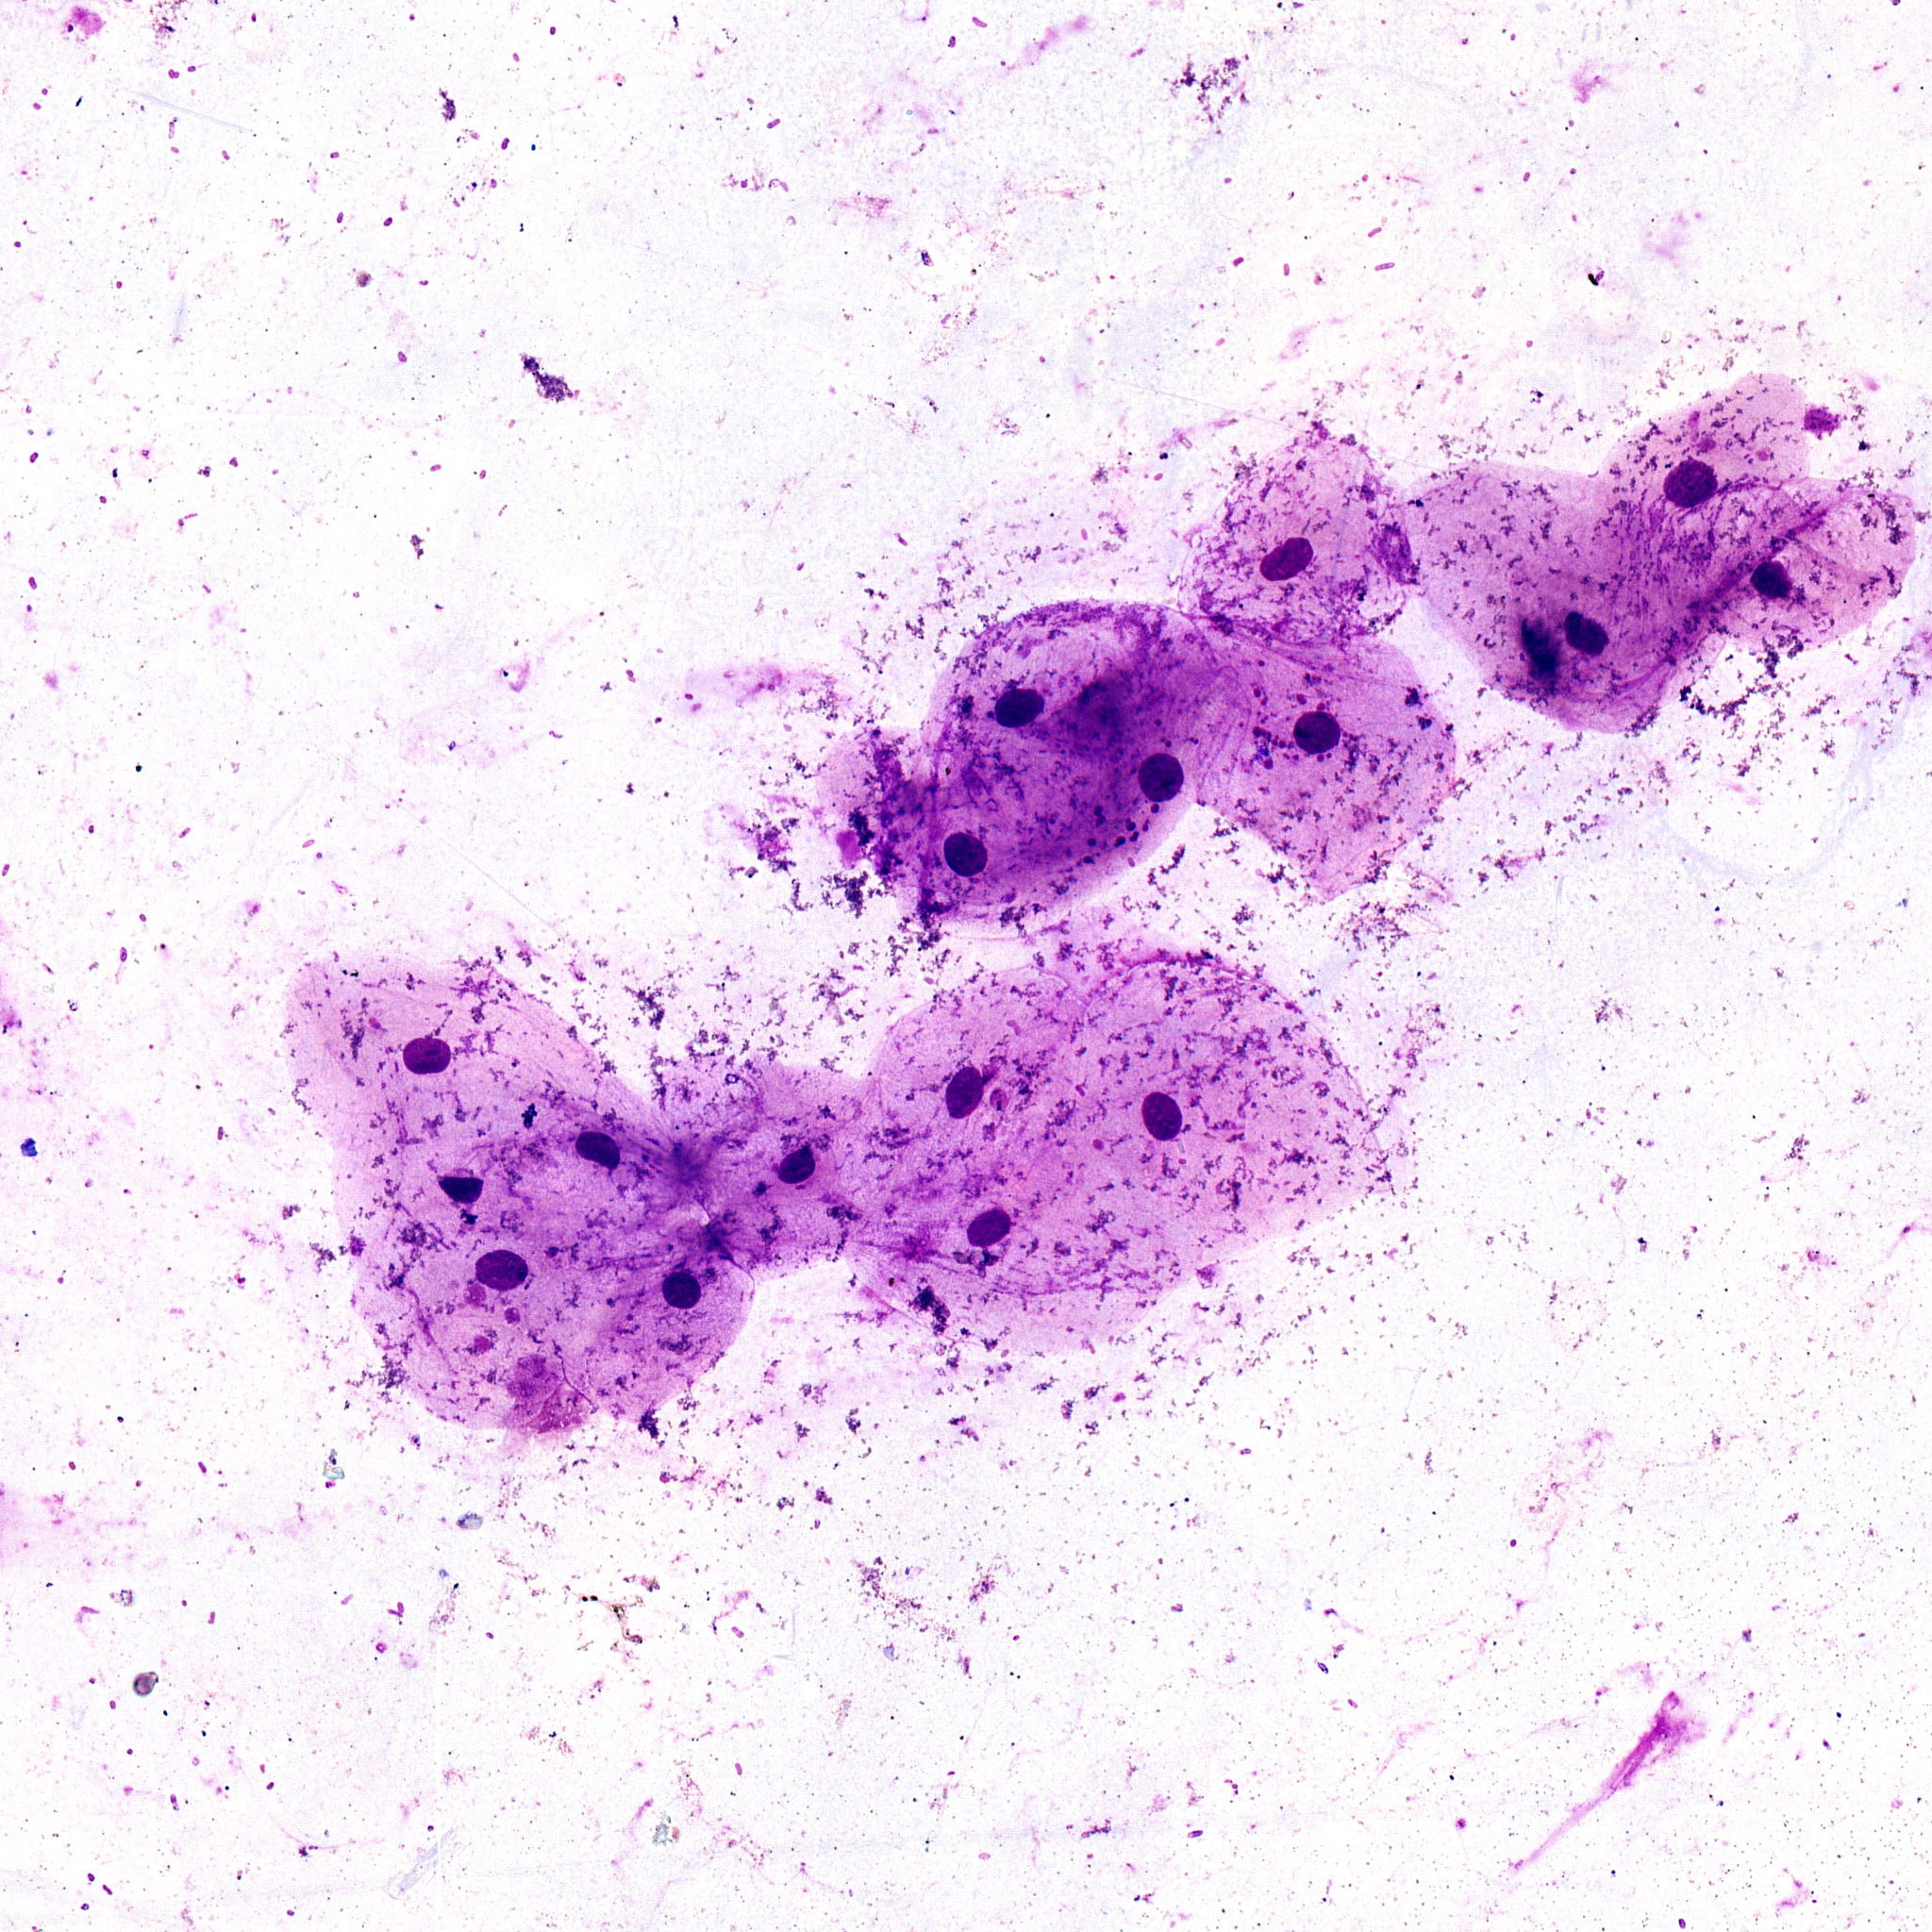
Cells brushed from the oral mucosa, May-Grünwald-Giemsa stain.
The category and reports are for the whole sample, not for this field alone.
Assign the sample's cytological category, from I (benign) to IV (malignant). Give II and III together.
Category I: benign squamous cells without atypia.
Original report on the patient: Mucous extravasation cyst.
Later read of this slide: Normal.
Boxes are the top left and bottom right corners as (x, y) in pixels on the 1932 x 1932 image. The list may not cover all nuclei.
Nuclei: (1665, 459), (1718, 508); (1259, 537), (1312, 582); (1750, 561), (1790, 600); (1565, 612), (1607, 655); (994, 691), (1042, 727); (1294, 711), (1341, 753); (1137, 754), (1183, 801); (943, 833), (987, 877); (404, 1038), (451, 1074); (946, 1066), (983, 1119); (1141, 1092), (1183, 1140); (575, 1132), (620, 1169); (777, 1144), (815, 1184); (438, 1176), (483, 1204); (967, 1207), (1010, 1248); (475, 1248), (528, 1291); (661, 1273), (702, 1308)